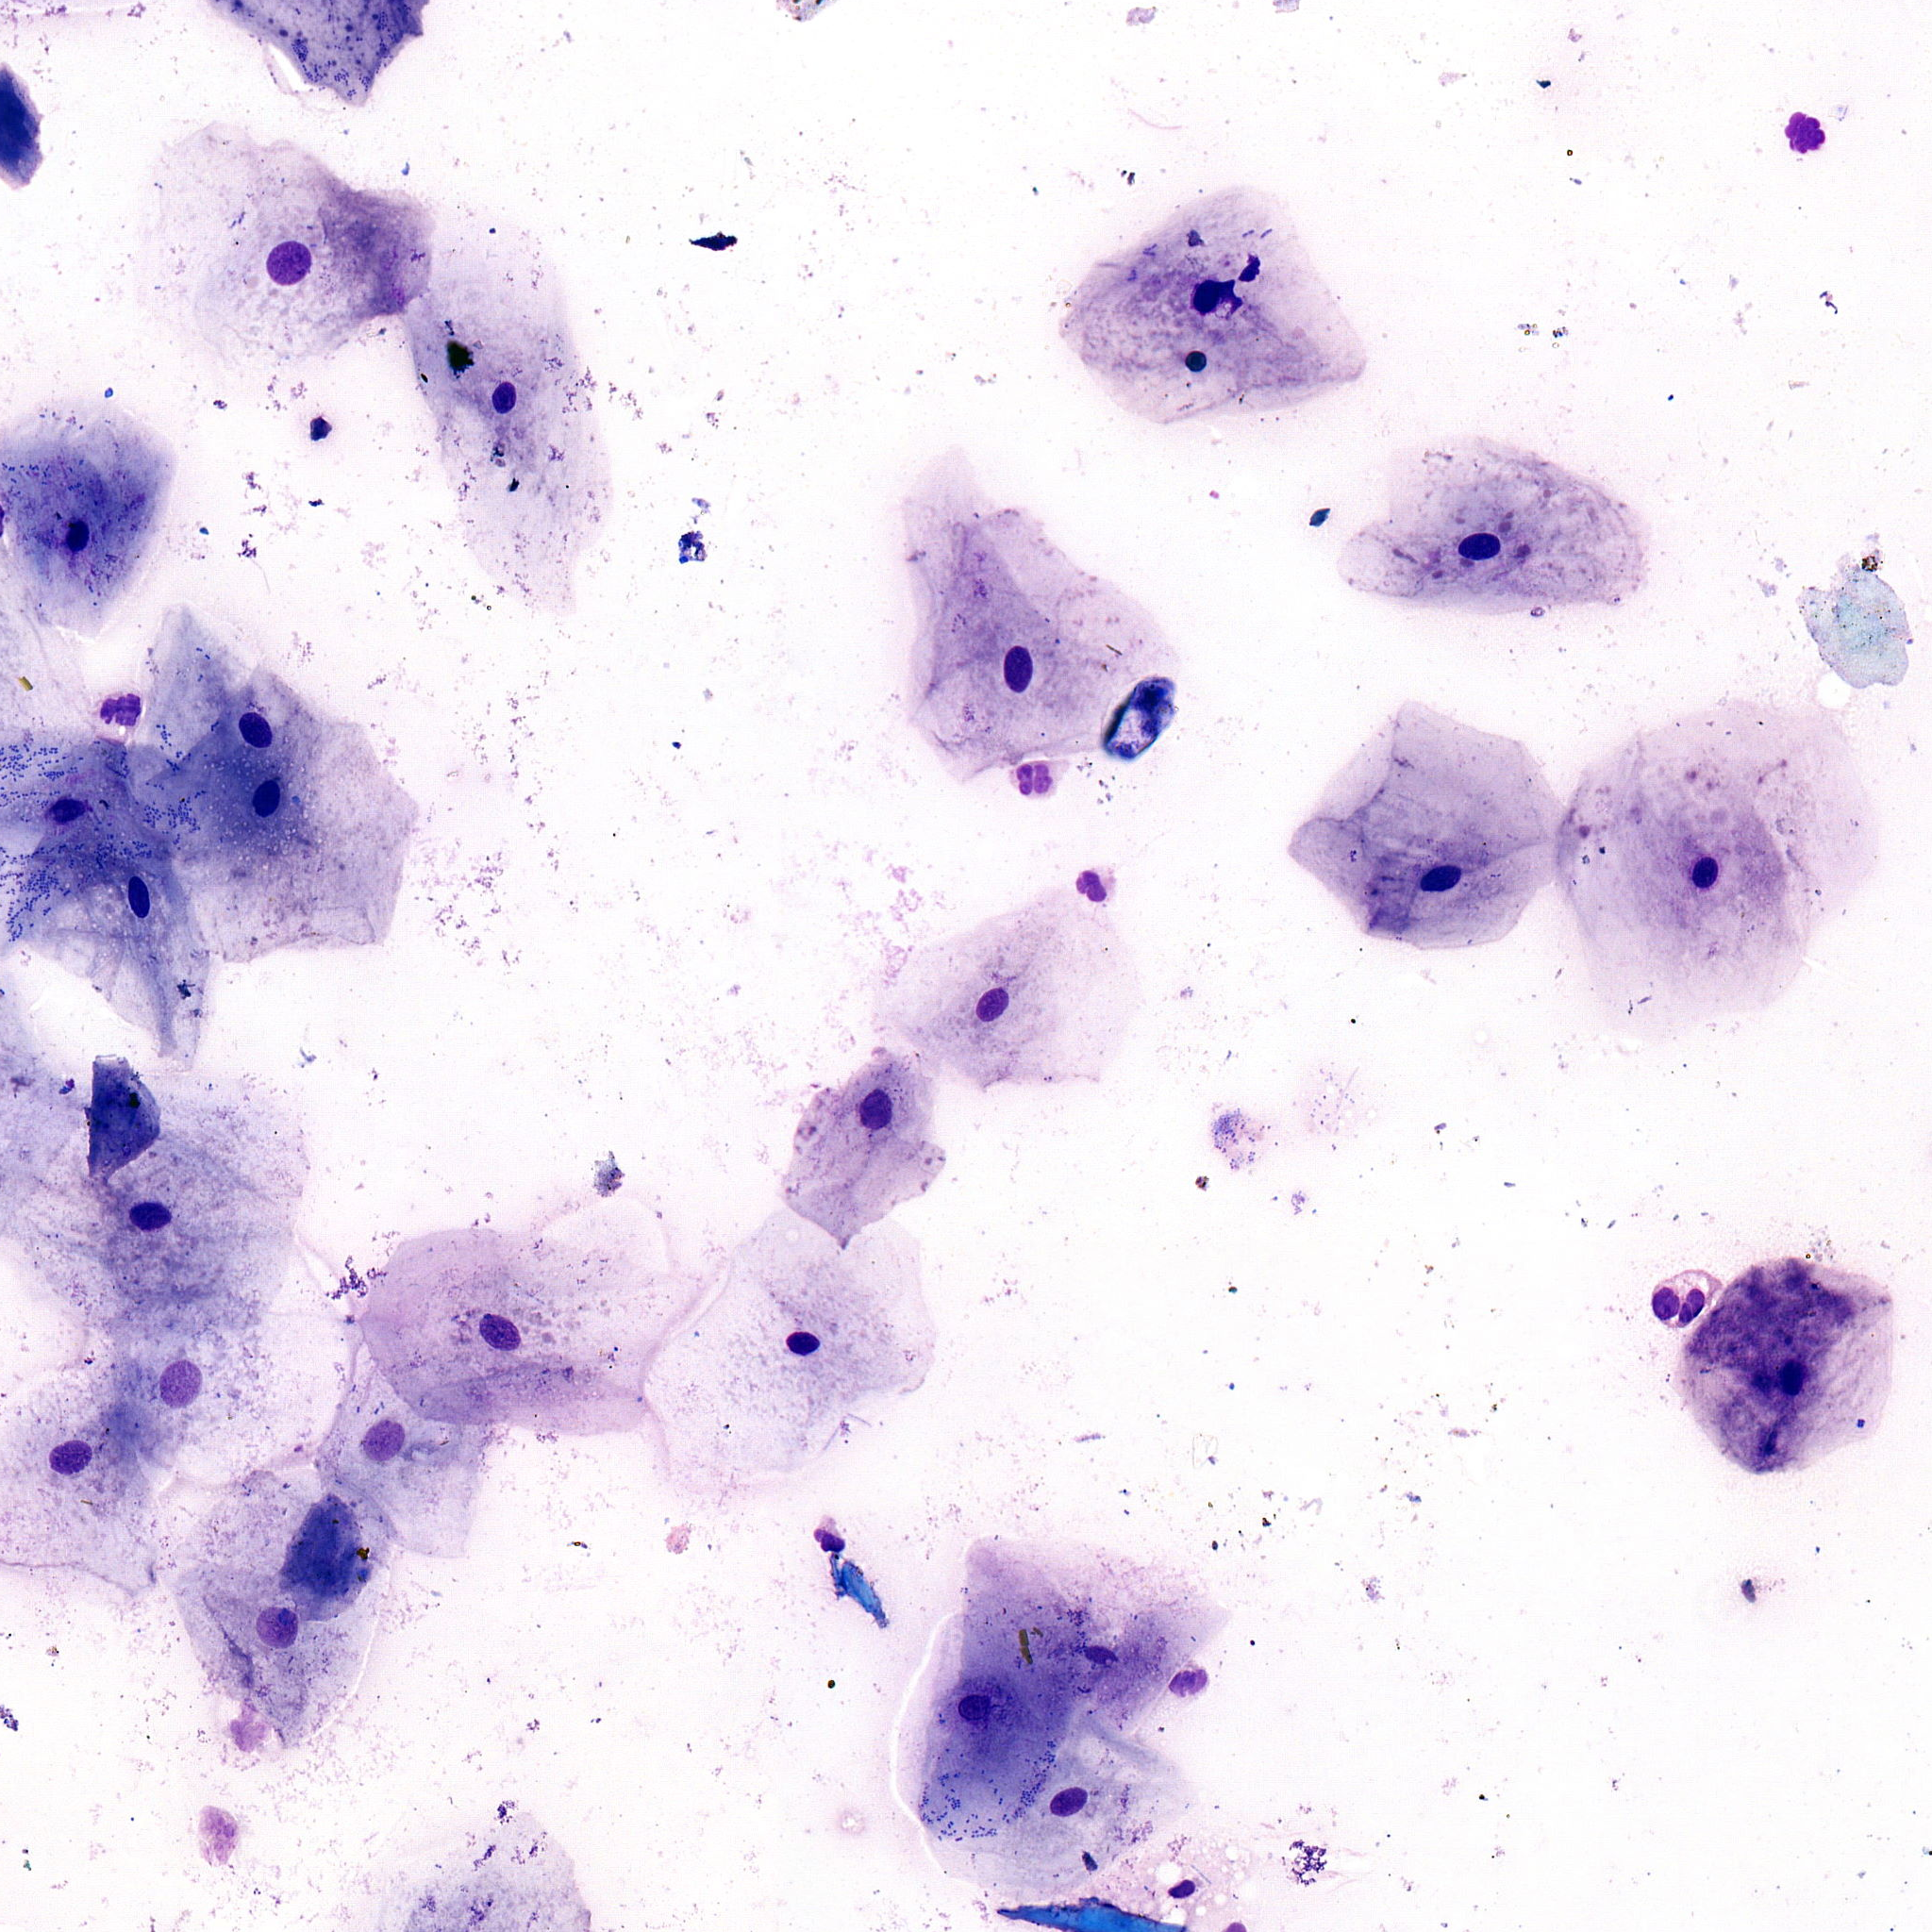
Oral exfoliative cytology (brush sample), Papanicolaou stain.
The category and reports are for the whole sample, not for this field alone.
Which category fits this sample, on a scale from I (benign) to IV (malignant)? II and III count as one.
Category I: benign squamous cells without atypia.
Patient's initial cytology report: Normal.
Review of this slide: NILM.
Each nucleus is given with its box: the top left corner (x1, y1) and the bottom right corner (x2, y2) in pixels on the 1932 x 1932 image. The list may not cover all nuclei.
Nuclei: x1=264, y1=241, x2=311, y2=285; x1=1193, y1=281, x2=1217, y2=311; x1=1186, y1=352, x2=1206, y2=372; x1=491, y1=381, x2=517, y2=413; x1=66, y1=520, x2=89, y2=553; x1=1458, y1=534, x2=1500, y2=559; x1=1003, y1=644, x2=1033, y2=693; x1=238, y1=712, x2=272, y2=749; x1=251, y1=780, x2=280, y2=818; x1=51, y1=799, x2=85, y2=824; x1=1693, y1=858, x2=1718, y2=889; x1=1421, y1=866, x2=1461, y2=891; x1=128, y1=876, x2=149, y2=918; x1=975, y1=988, x2=1010, y2=1024; x1=858, y1=1089, x2=891, y2=1128; x1=130, y1=1203, x2=171, y2=1230; x1=477, y1=1314, x2=521, y2=1351; x1=785, y1=1331, x2=820, y2=1356; x1=1778, y1=1360, x2=1807, y2=1394; x1=159, y1=1360, x2=202, y2=1407; x1=364, y1=1421, x2=405, y2=1460; x1=49, y1=1441, x2=92, y2=1474; x1=257, y1=1607, x2=298, y2=1648; x1=958, y1=1693, x2=991, y2=1721; x1=1048, y1=1787, x2=1087, y2=1817